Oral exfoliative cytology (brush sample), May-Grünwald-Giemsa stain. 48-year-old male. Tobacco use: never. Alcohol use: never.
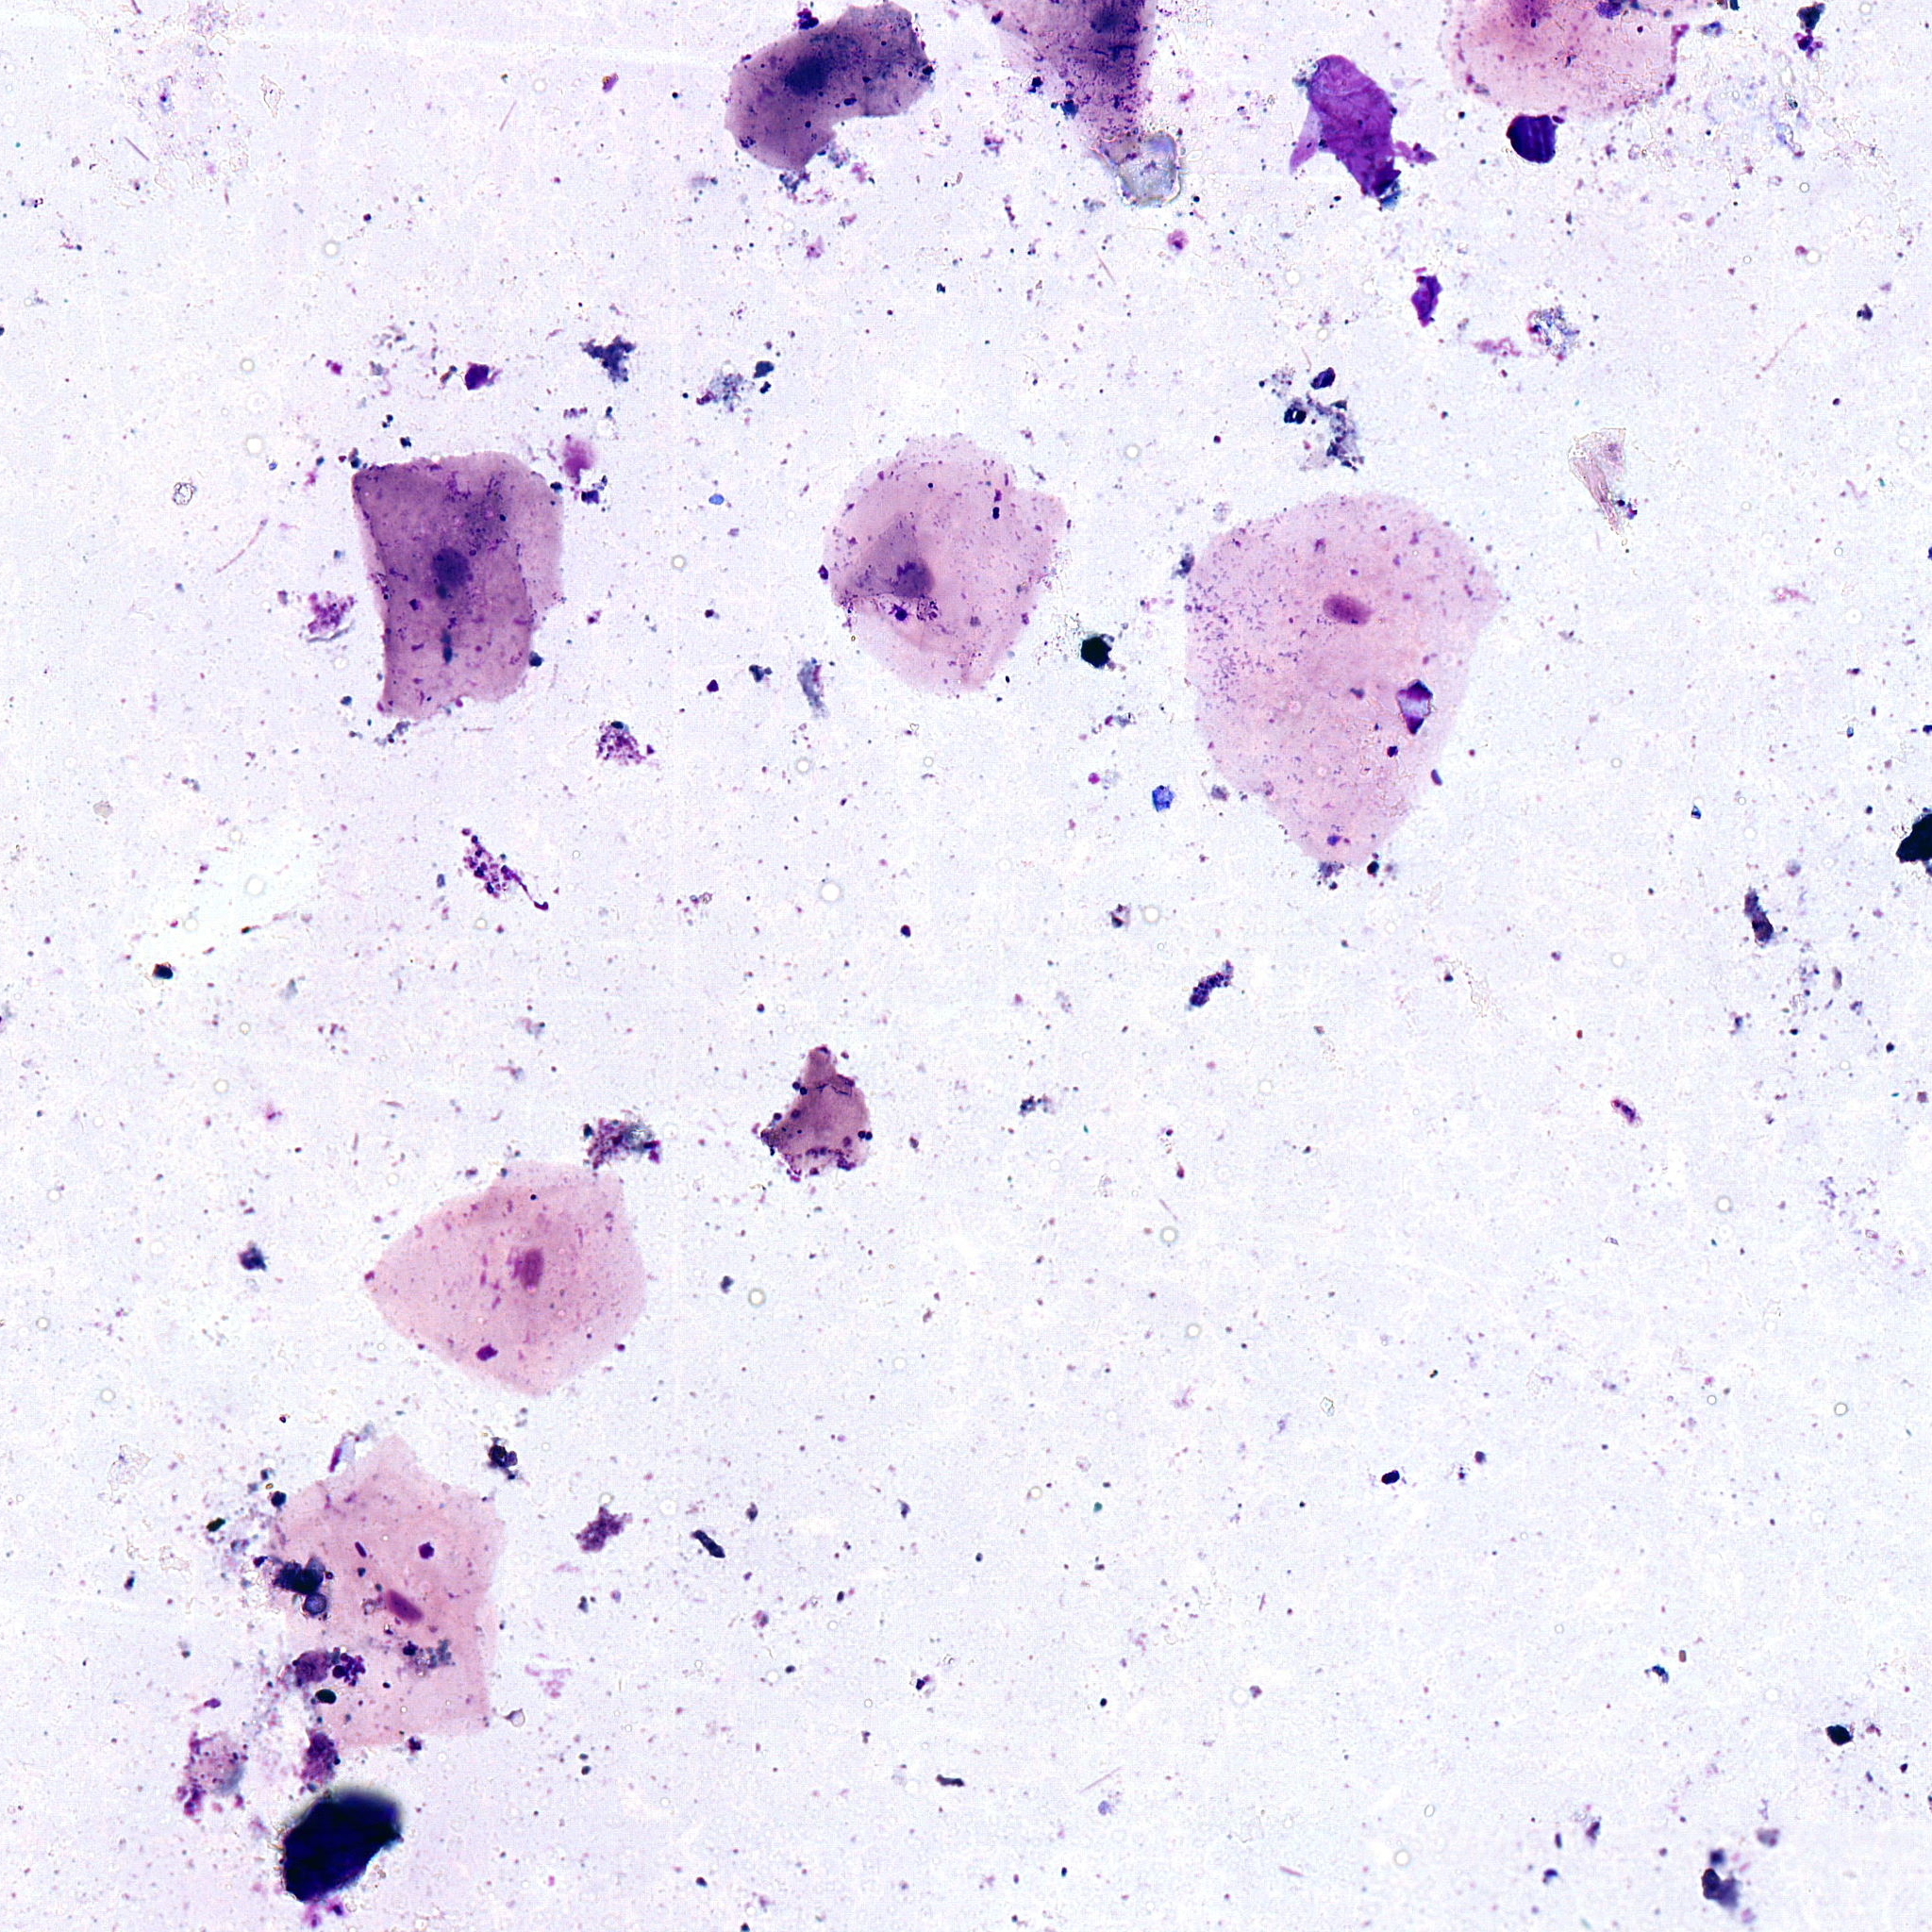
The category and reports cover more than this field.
Cytological category of the sample: I of IV, normal or benign squamous epithelial cells, no cytological atypia.
Original report on the patient: Normal.
Later read of this slide: NILM.
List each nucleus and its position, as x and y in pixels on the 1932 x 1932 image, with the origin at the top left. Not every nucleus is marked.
Nuclei: x=1528, y=13; x=1116, y=22; x=841, y=51; x=807, y=77; x=452, y=574; x=913, y=579; x=1349, y=610; x=529, y=1268; x=403, y=1606